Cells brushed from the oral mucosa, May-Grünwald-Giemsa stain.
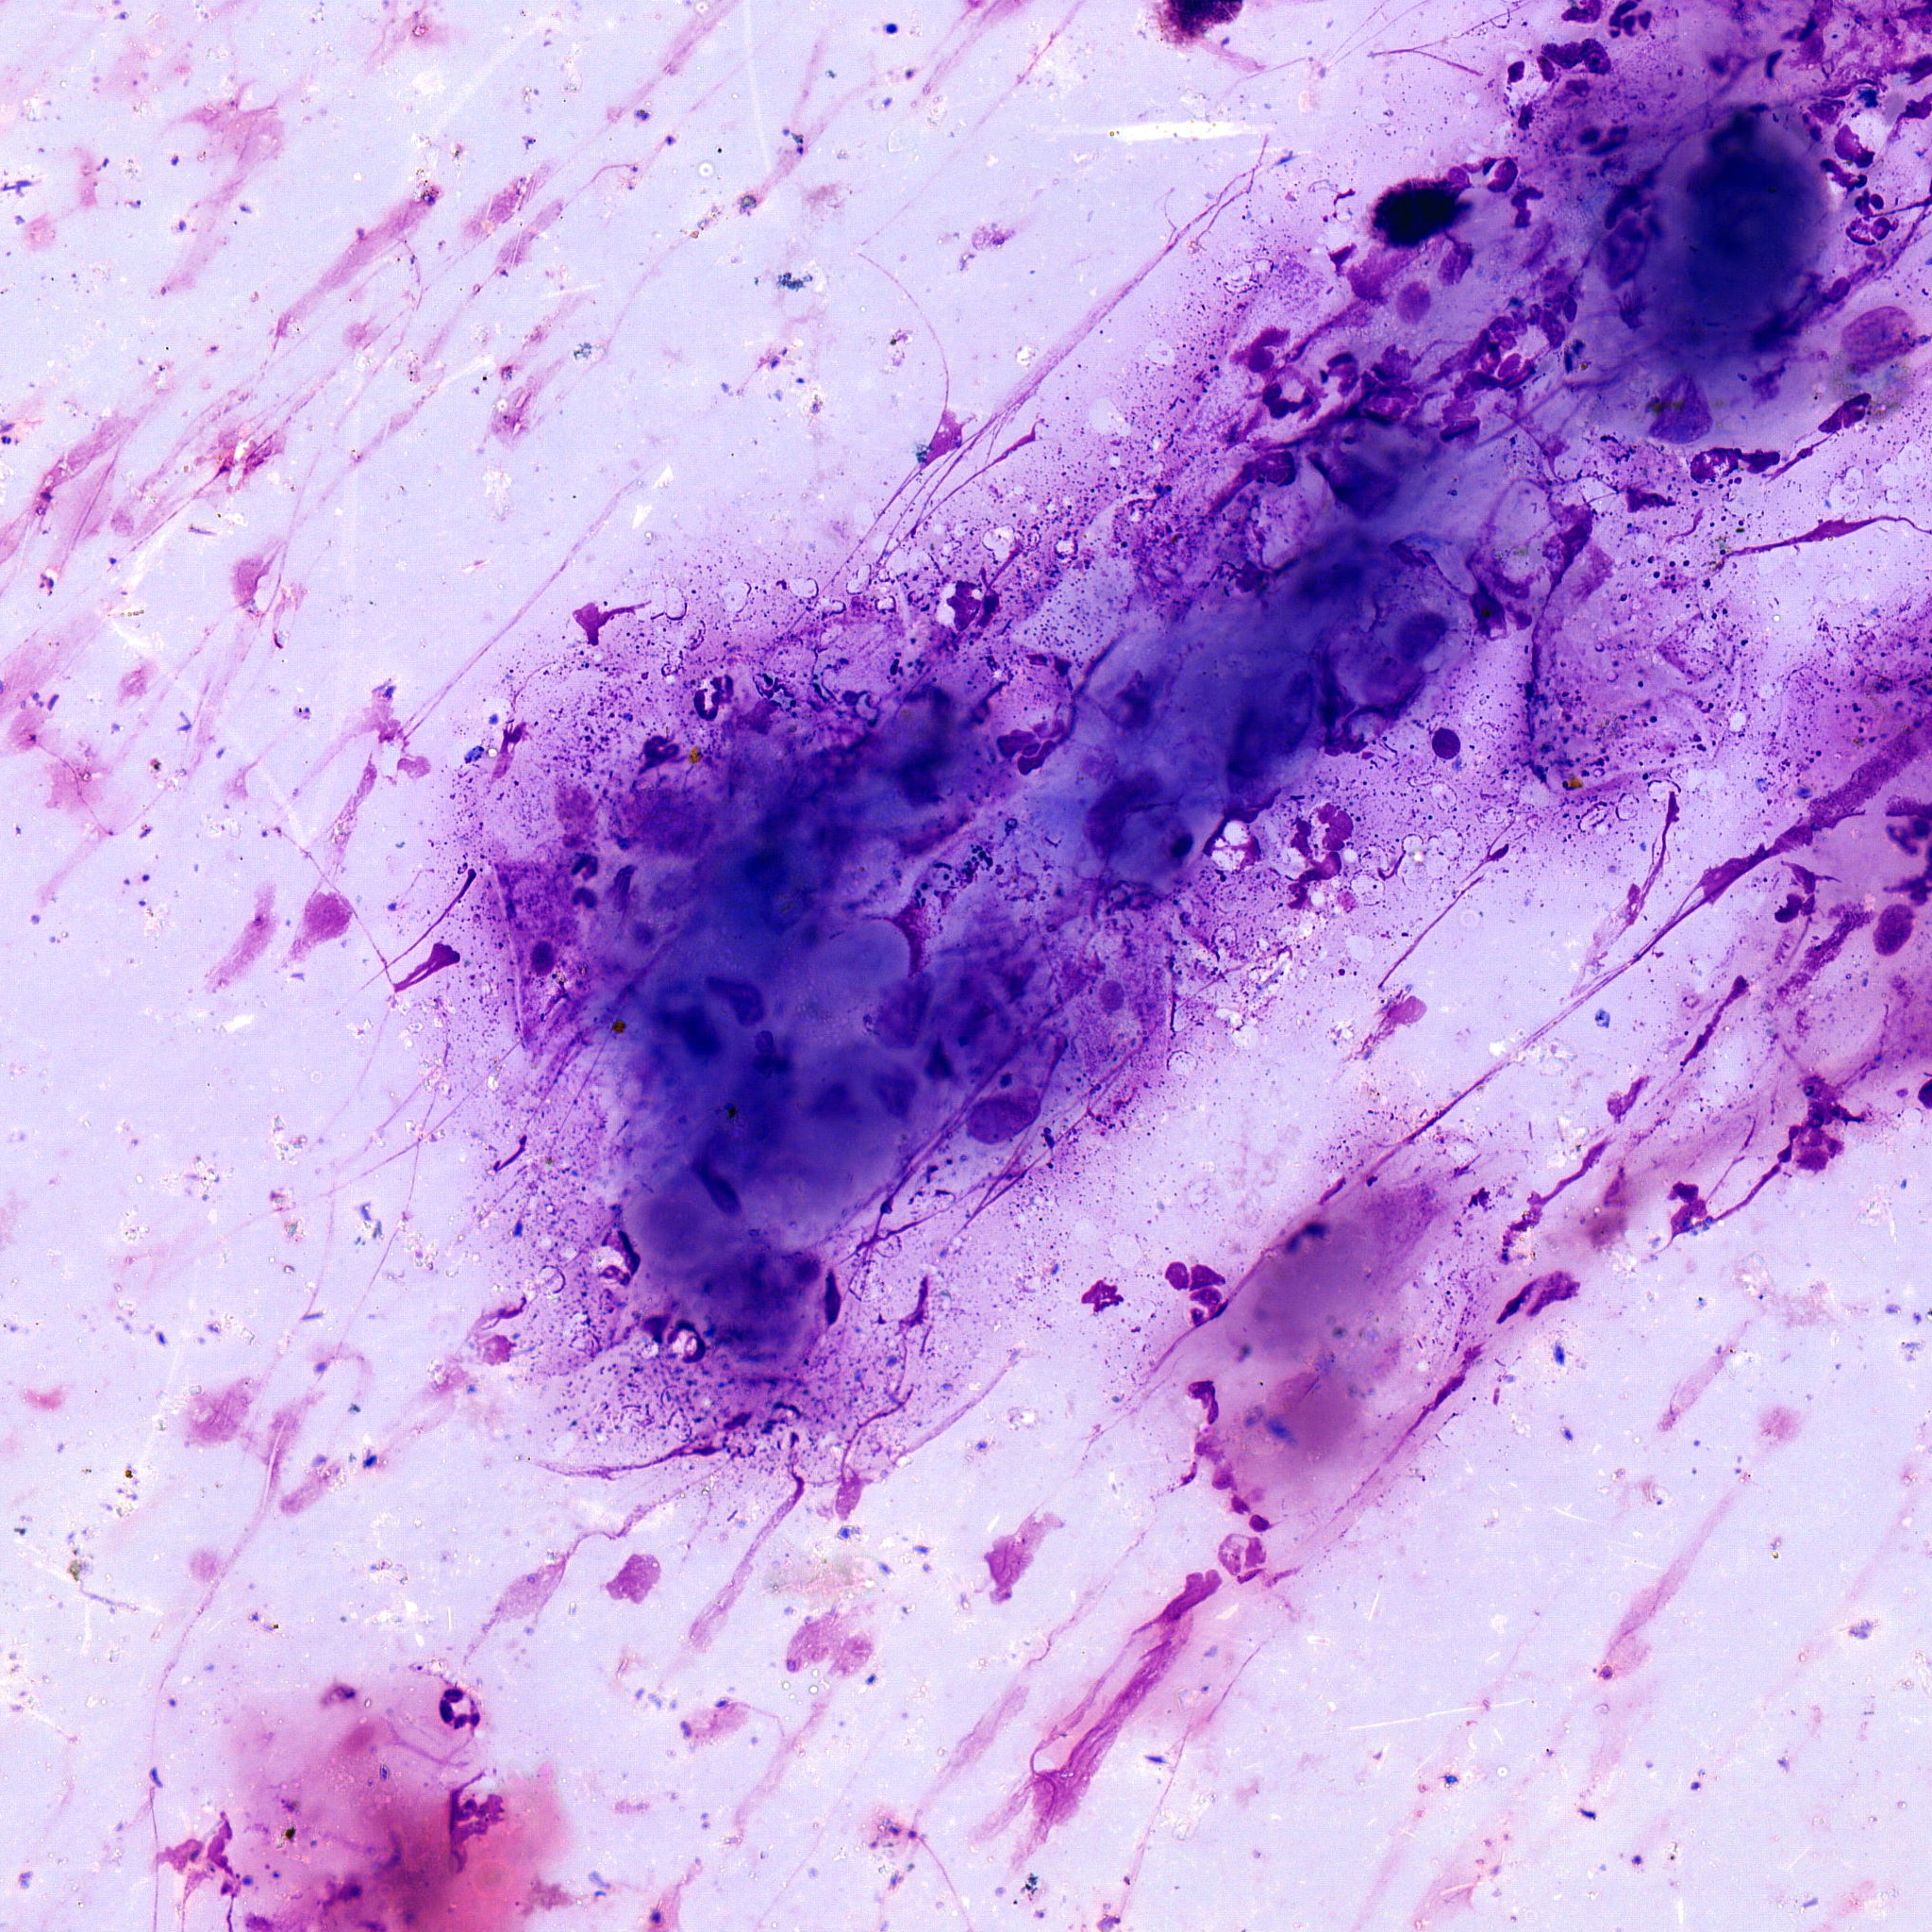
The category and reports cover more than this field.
Sample category IV (scale I to IV): malignant cells.
Patient's initial cytology report: Squamous cell carcinoma.
Review of this slide: SCC (overlapped with inflammation, fibrin material).
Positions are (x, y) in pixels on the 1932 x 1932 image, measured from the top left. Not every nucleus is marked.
Nuclei: (1882, 338); (1680, 409); (1362, 488); (1123, 814); (904, 1010); (690, 1035); (1004, 1115); (716, 1188)